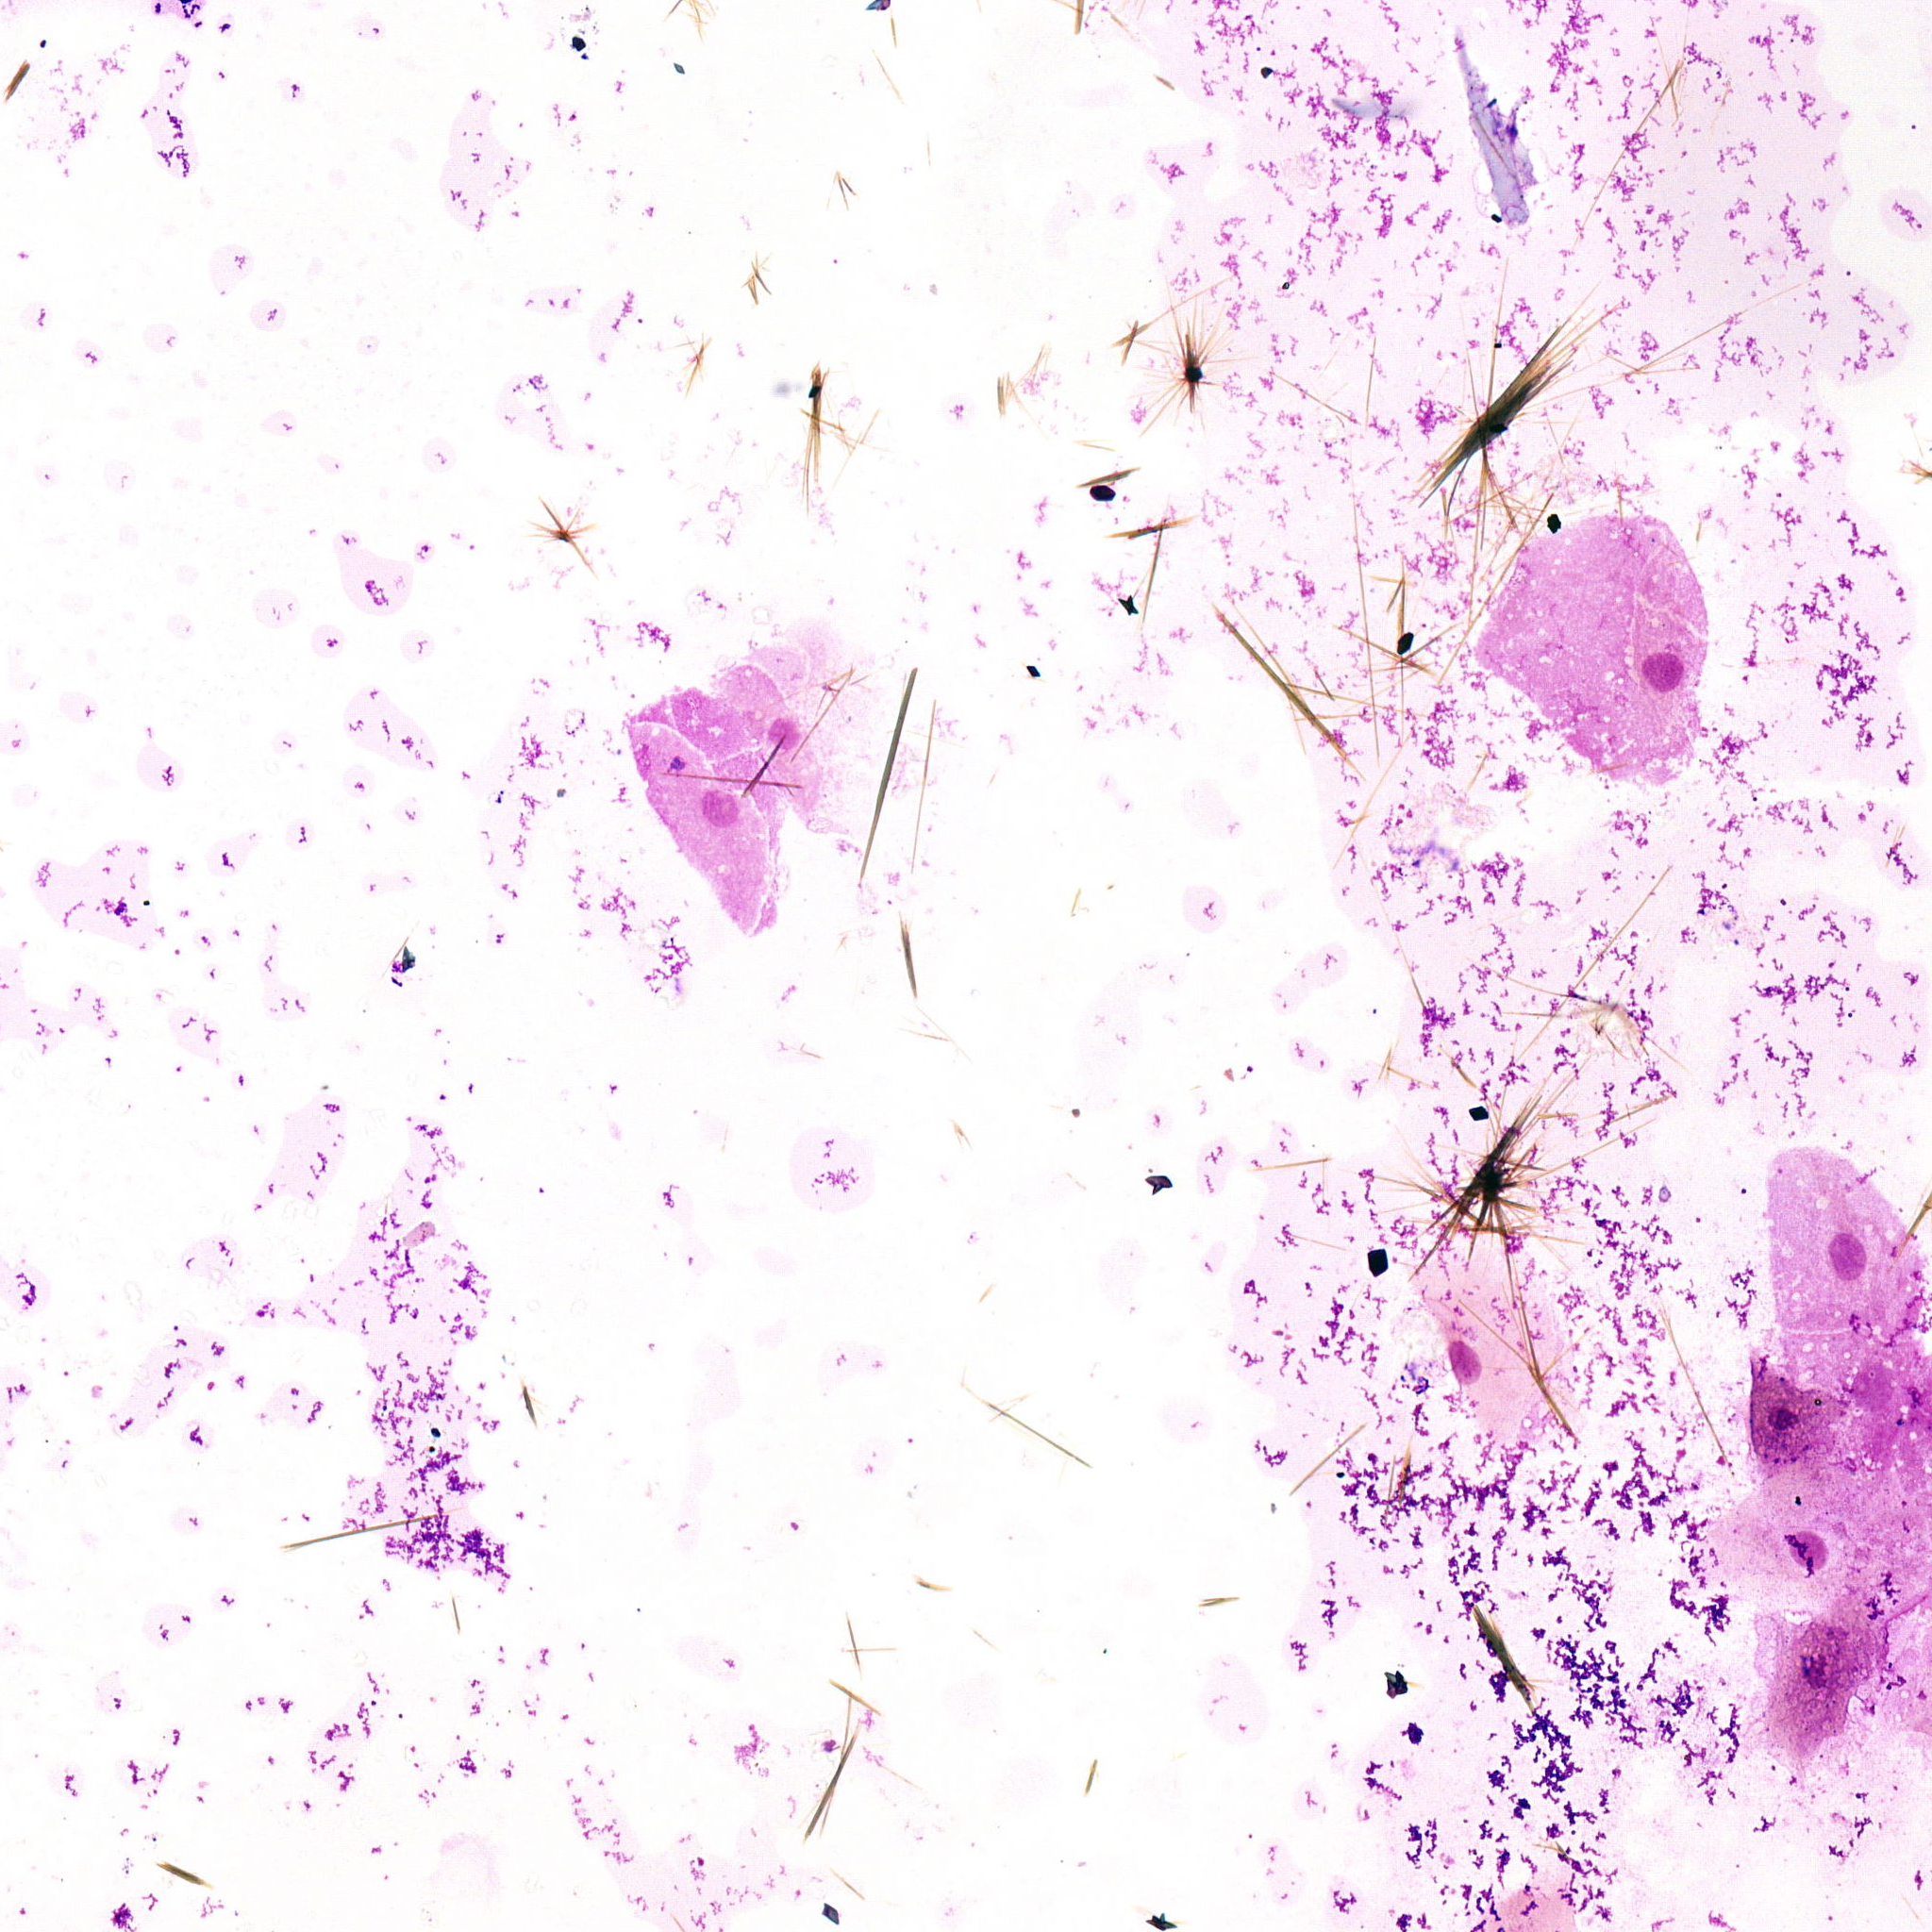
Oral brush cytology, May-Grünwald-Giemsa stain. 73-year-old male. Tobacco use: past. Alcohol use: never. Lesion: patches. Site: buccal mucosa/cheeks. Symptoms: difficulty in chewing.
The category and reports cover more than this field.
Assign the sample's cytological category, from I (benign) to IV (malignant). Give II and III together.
Category I: normal or benign squamous epithelial cells, no cytological atypia.
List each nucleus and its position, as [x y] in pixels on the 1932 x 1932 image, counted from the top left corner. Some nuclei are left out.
Nuclei: [1663 671]; [784 734]; [719 809]; [1847 1257]; [1465 1363]; [1783 1417]; [1809 1550]
Patient's initial cytology report: Normal.
Review of this slide: NILM.